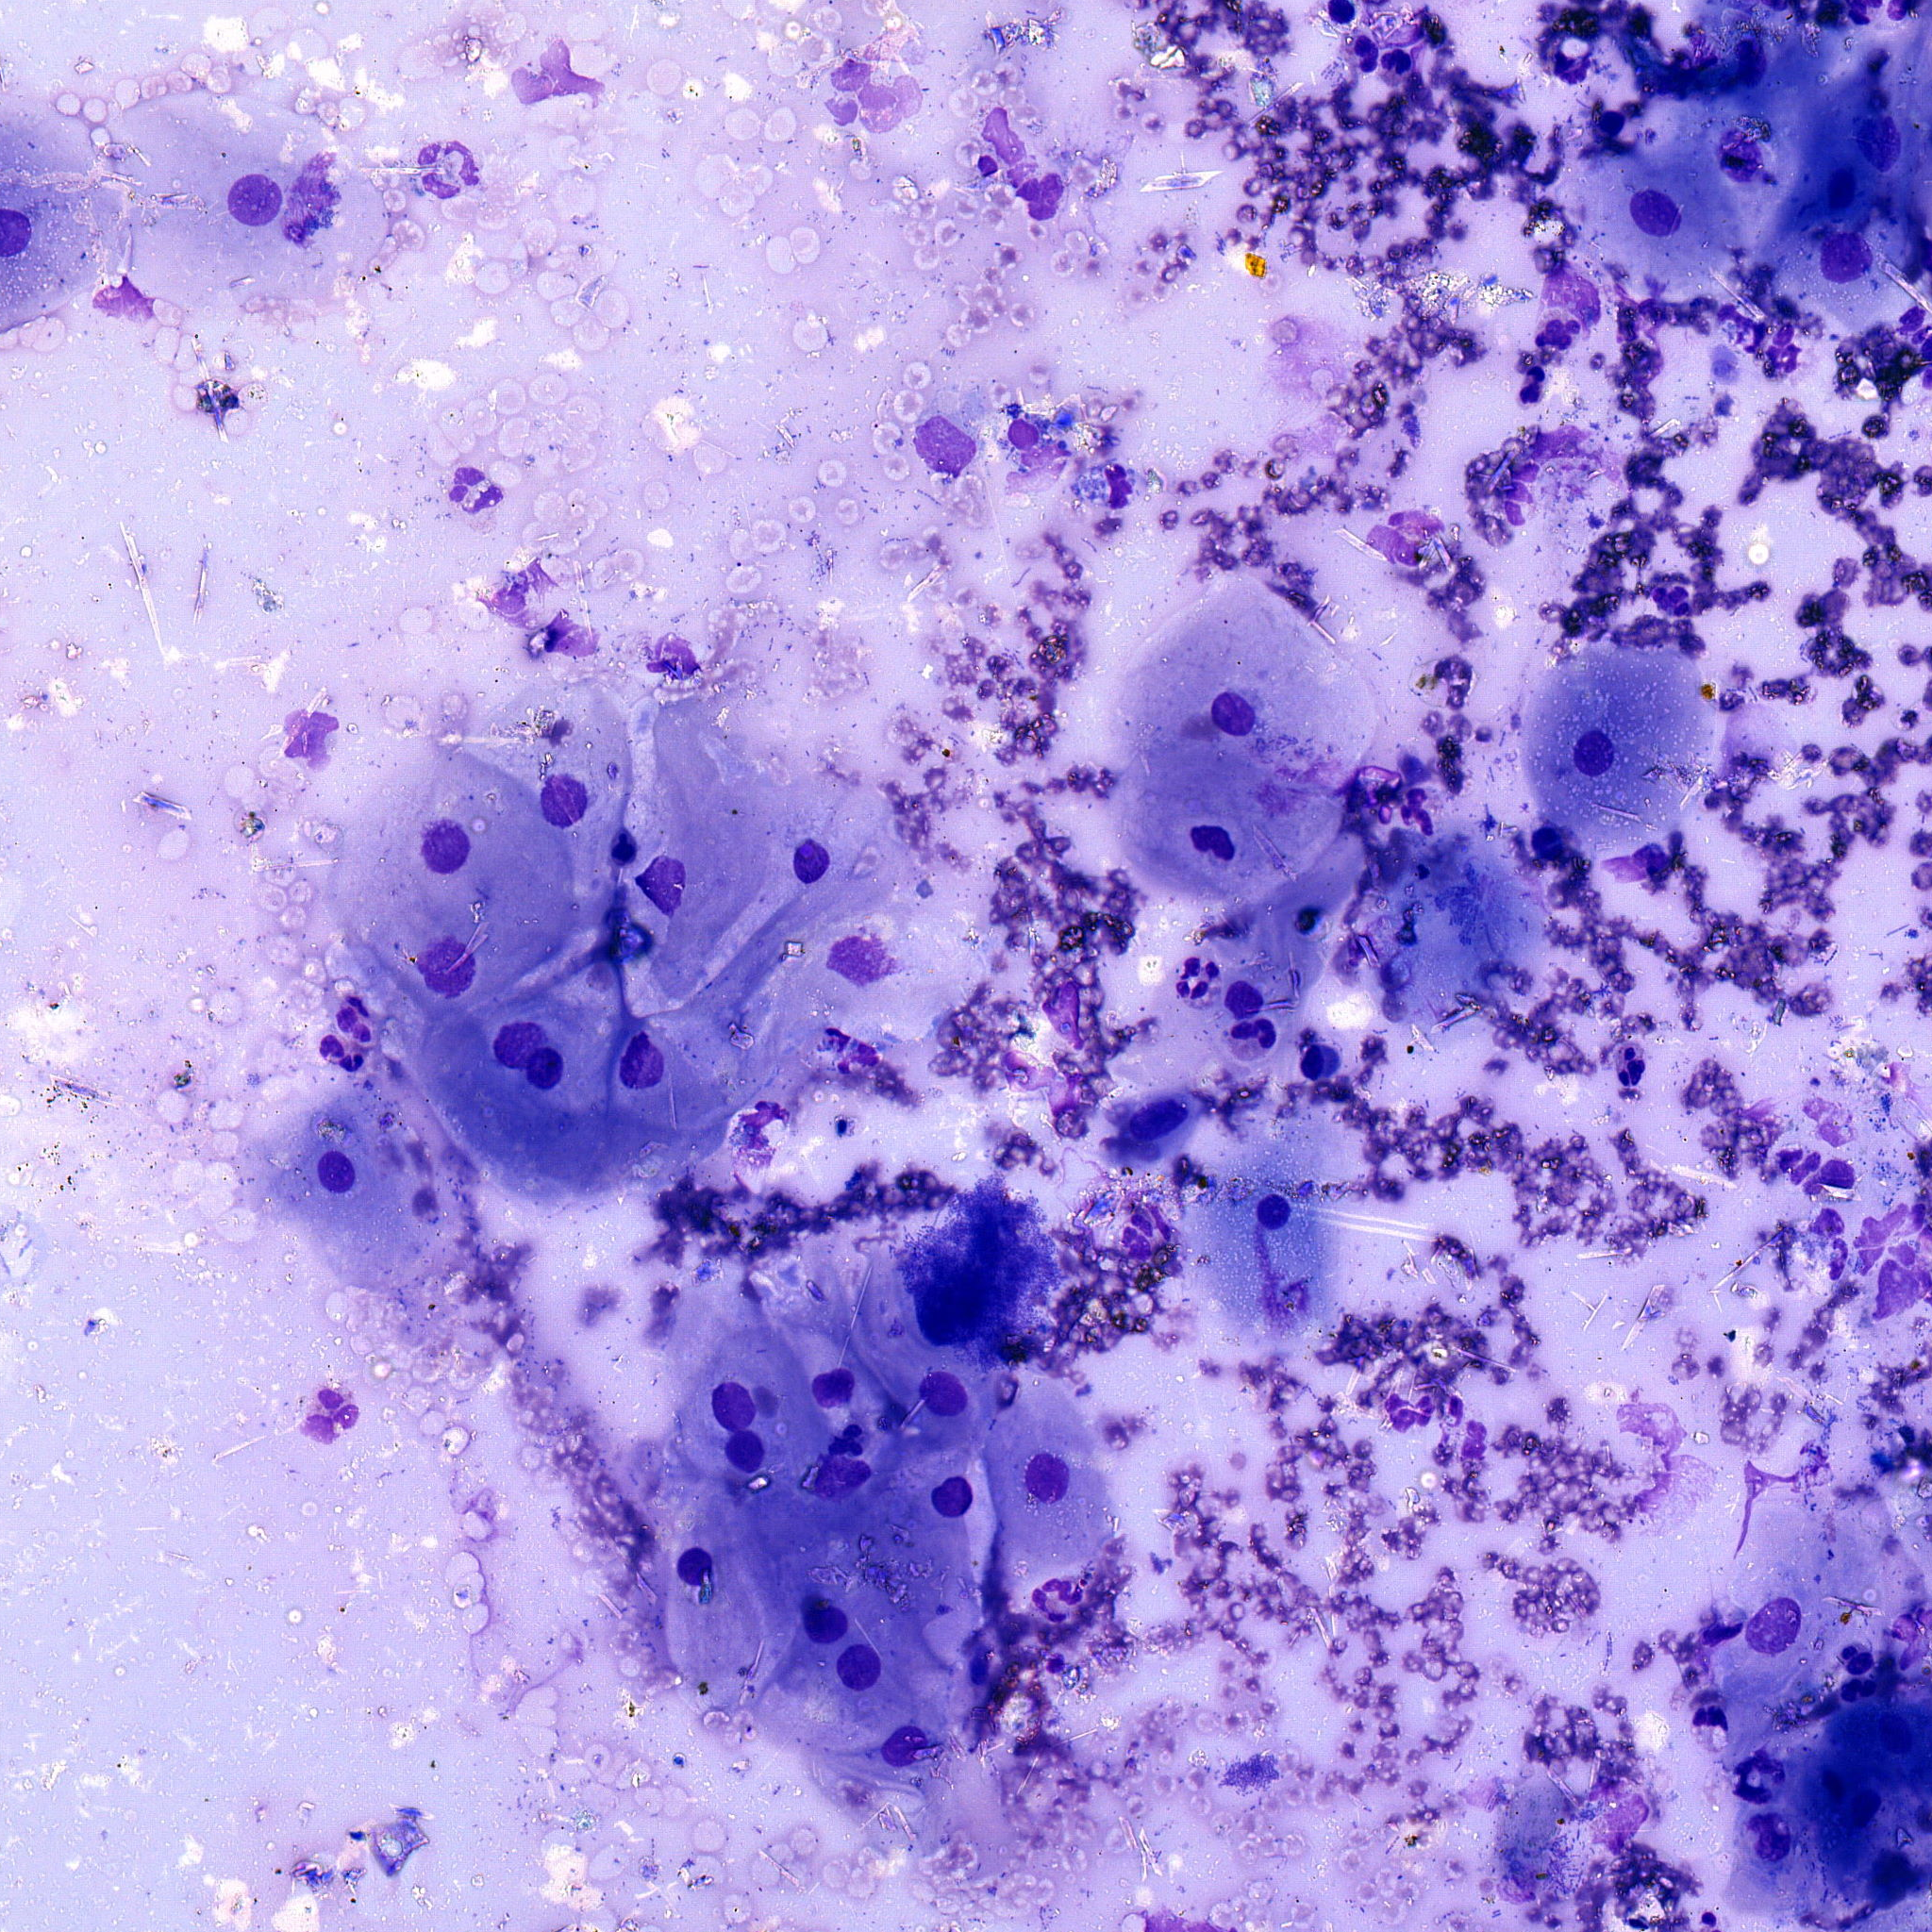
Oral brush cytology, MGG stain.
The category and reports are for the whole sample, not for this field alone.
Cytological category of the sample: IV of IV, malignant cells.
Original report on the patient: Squamous cell carcinoma.
Later read of this slide: SCC.
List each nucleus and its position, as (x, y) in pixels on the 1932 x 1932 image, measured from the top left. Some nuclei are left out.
Nuclei: (1878, 144); (1741, 160); (1841, 187); (254, 200); (1655, 212); (1846, 257); (1232, 713); (1593, 753); (564, 801); (445, 848); (812, 862); (446, 967); (543, 1068); (1159, 1120); (1274, 1212); (943, 1393); (743, 1451); (1048, 1479); (951, 1496); (824, 1619); (858, 1667); (1892, 1733); (902, 1746); (1866, 1808)